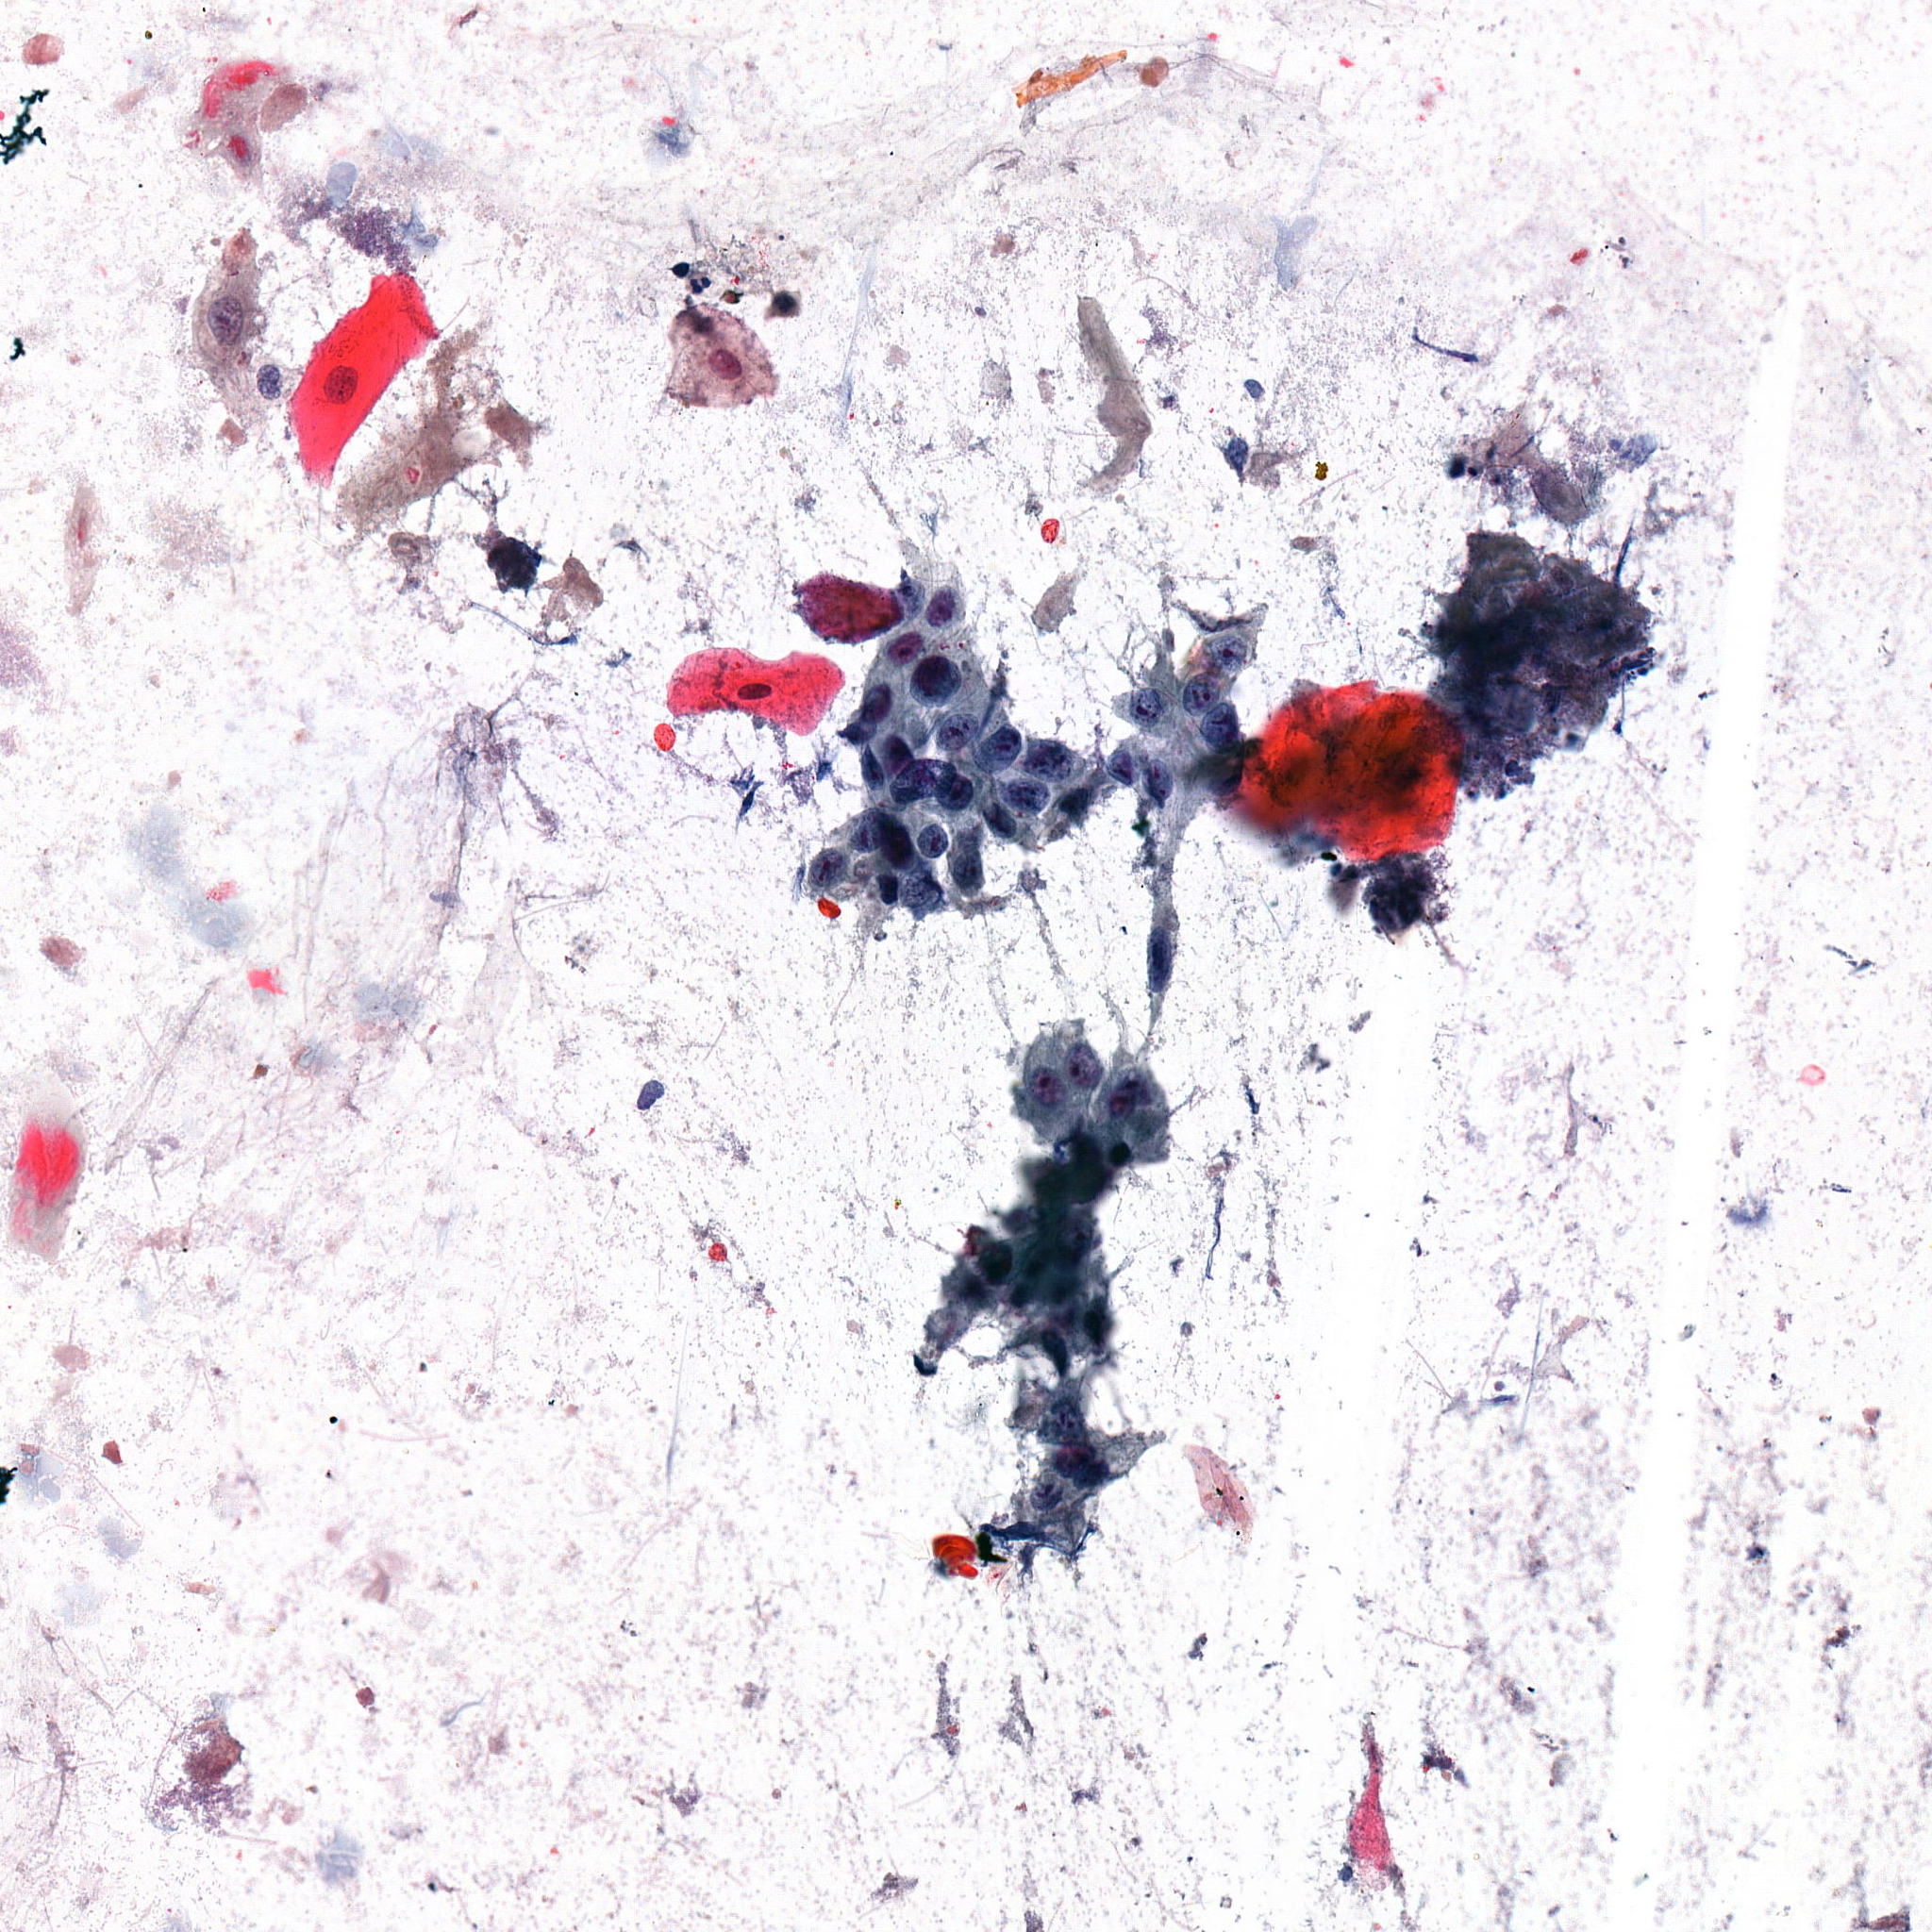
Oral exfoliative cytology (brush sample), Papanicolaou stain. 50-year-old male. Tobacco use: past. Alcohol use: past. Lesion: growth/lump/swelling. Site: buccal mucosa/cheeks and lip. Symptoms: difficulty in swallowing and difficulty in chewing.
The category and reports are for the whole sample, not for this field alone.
Cytological category of the sample: IV of IV, malignant cells.
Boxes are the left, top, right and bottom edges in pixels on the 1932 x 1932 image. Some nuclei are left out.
Nuclei: left=207, top=296, right=243, bottom=342; left=707, top=349, right=742, bottom=381; left=258, top=365, right=281, bottom=399; left=323, top=365, right=358, bottom=404; left=927, top=591, right=954, bottom=628; left=888, top=633, right=923, bottom=670; left=1211, top=635, right=1245, bottom=669; left=910, top=658, right=963, bottom=709; left=737, top=682, right=773, bottom=700; left=1183, top=673, right=1221, bottom=714; left=863, top=685, right=891, bottom=722; left=1132, top=689, right=1163, bottom=725; left=1201, top=704, right=1239, bottom=748; left=938, top=714, right=978, bottom=750; left=974, top=725, right=1022, bottom=774; left=1024, top=740, right=1072, bottom=783; left=860, top=744, right=883, bottom=789; left=1107, top=750, right=1132, bottom=786; left=891, top=758, right=957, bottom=804; left=1141, top=759, right=1172, bottom=807; left=1001, top=778, right=1050, bottom=813; left=983, top=804, right=1017, bottom=839; left=849, top=809, right=889, bottom=855; left=917, top=824, right=947, bottom=858; left=809, top=850, right=847, bottom=891; left=901, top=869, right=943, bottom=921; left=1068, top=1047, right=1098, bottom=1085; left=1032, top=1071, right=1065, bottom=1104; left=1110, top=1075, right=1151, bottom=1118; left=1031, top=1480, right=1063, bottom=1511
Original report on the patient: Squamous cell carcinoma.
Later read of this slide: Many malignant cells clusters but obscured; SCC.